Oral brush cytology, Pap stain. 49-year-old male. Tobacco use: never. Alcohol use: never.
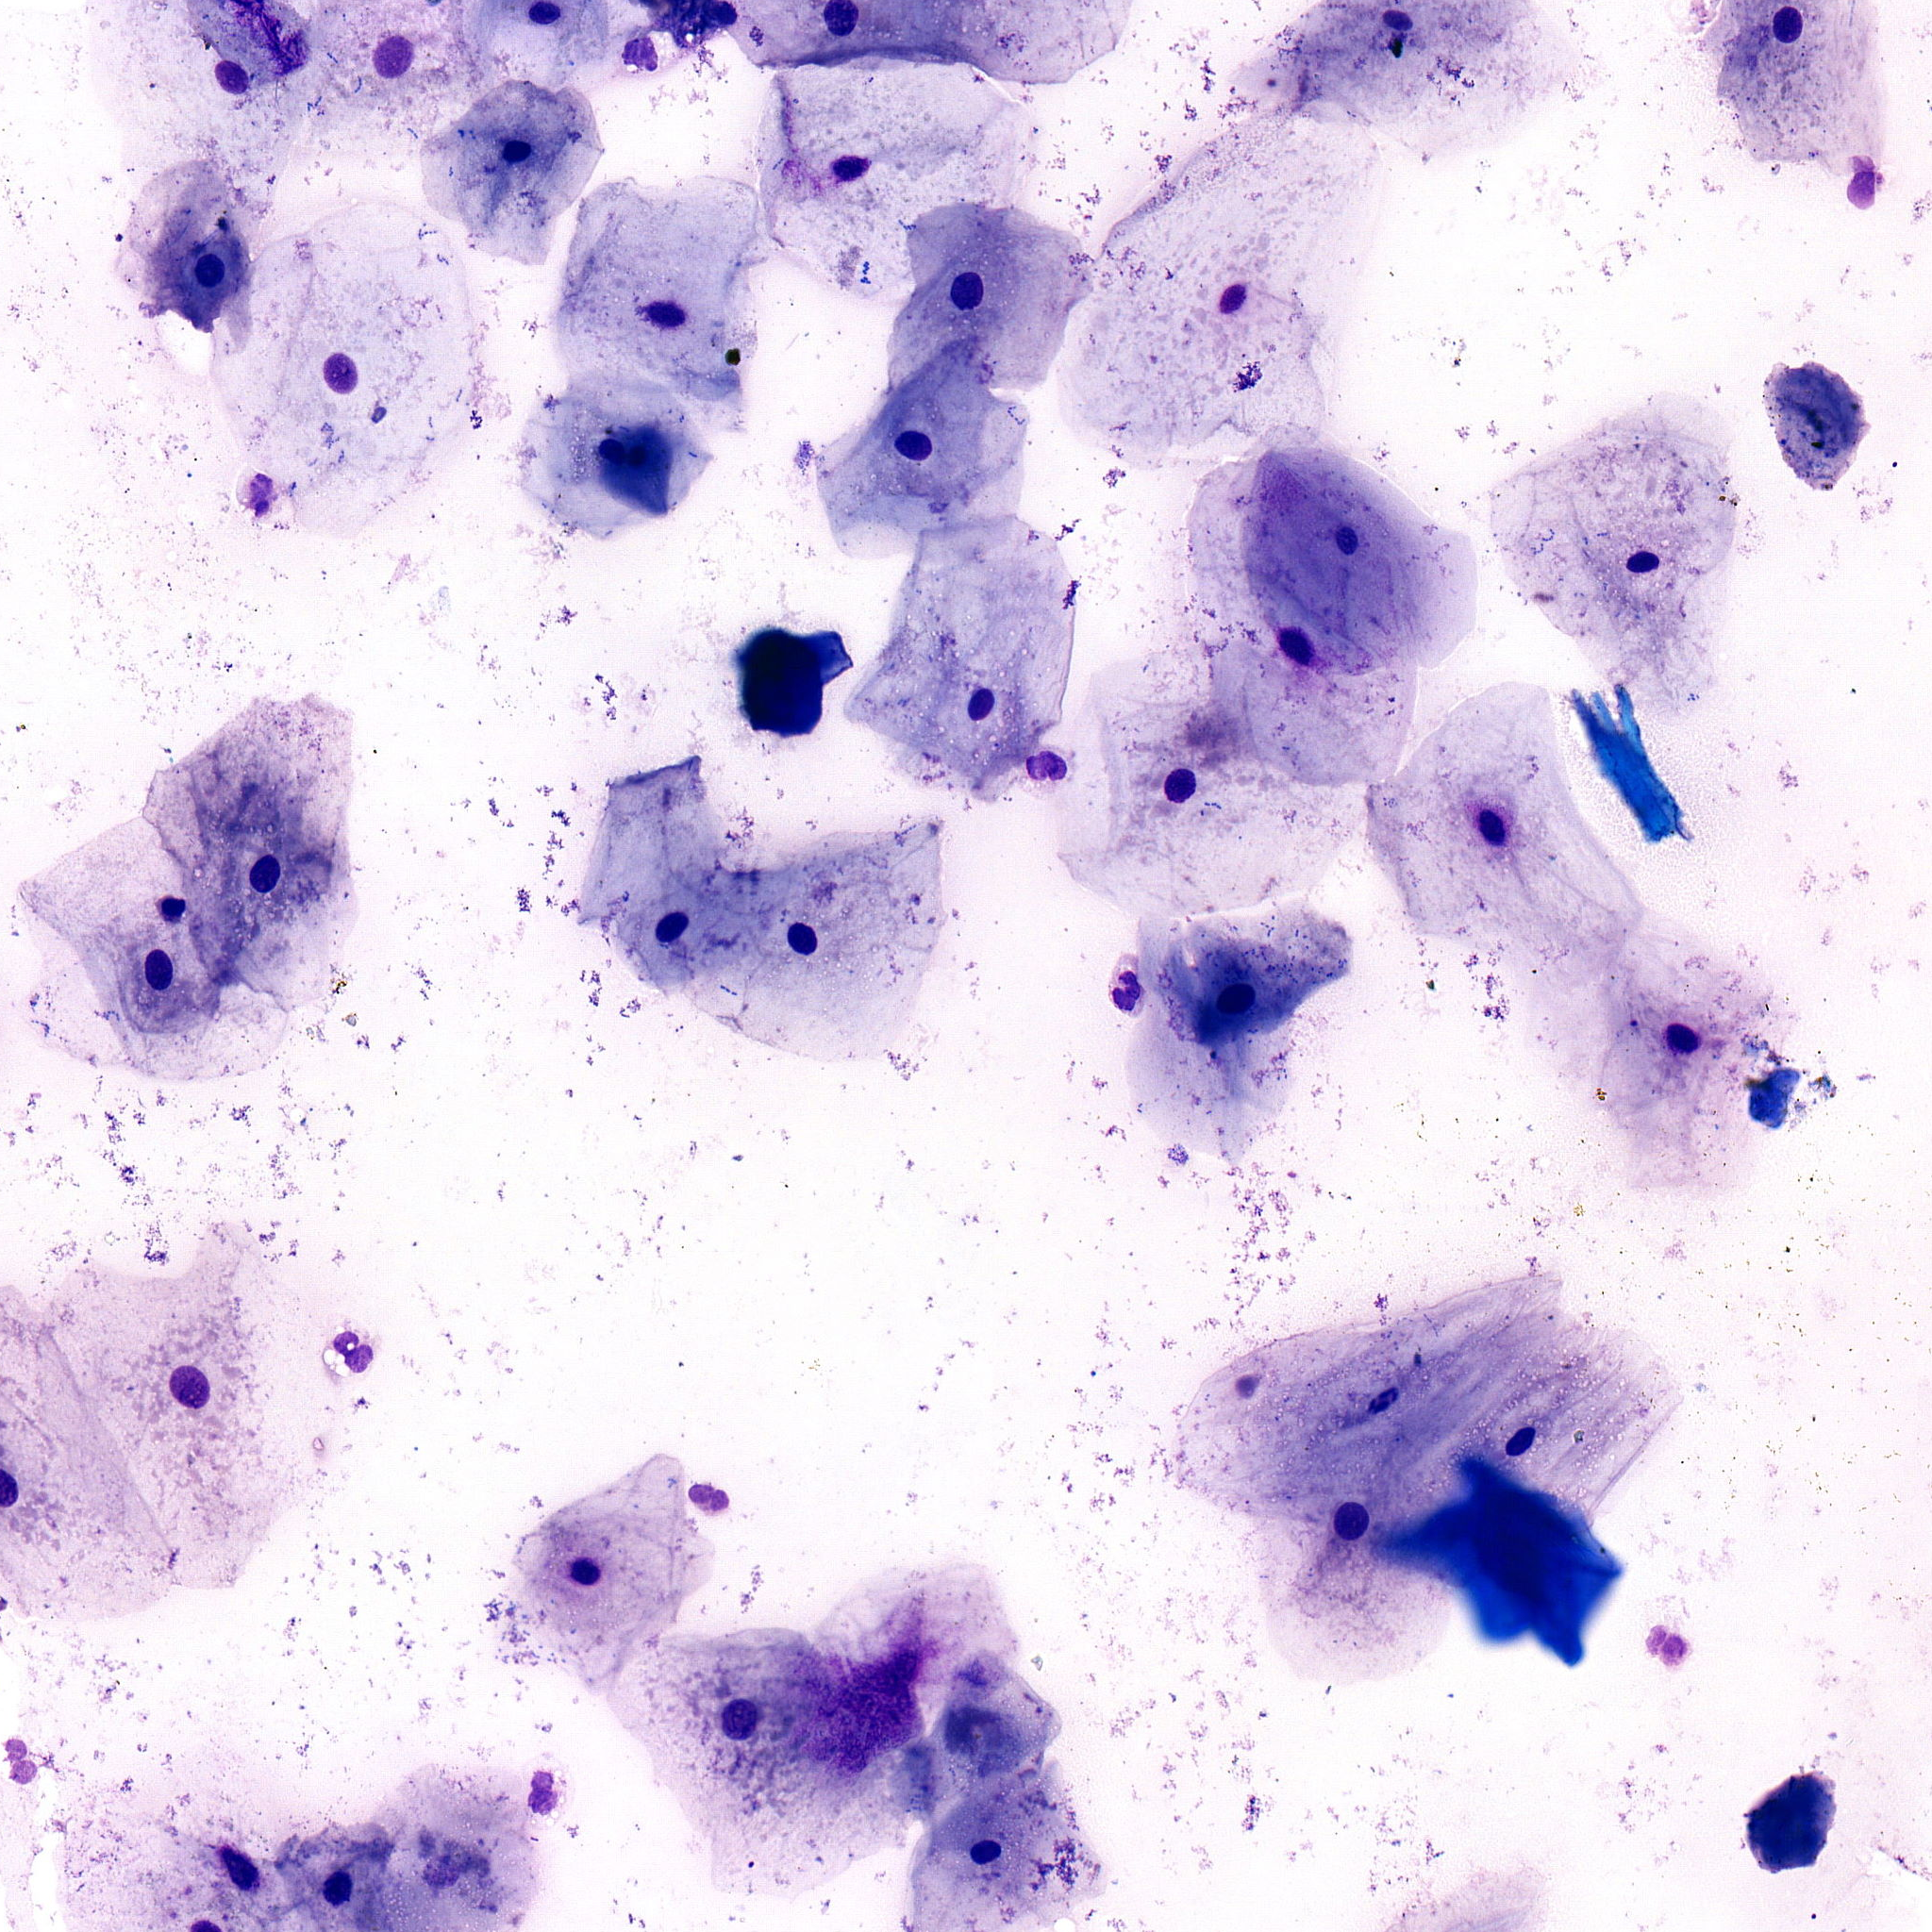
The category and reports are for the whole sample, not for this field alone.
Sample category I (scale I to IV): normal or benign squamous epithelial cells, no cytological atypia.
Original report on the patient: Normal.
Later read of this slide: NILM.
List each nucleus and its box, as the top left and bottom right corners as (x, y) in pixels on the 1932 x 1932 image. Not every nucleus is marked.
Nuclei: (527, 2), (559, 25); (824, 0), (858, 36); (1382, 10), (1413, 31); (1774, 6), (1803, 42); (374, 35), (415, 78); (214, 61), (249, 93); (502, 141), (532, 163); (831, 154), (869, 180); (195, 255), (224, 286); (952, 273), (983, 308); (1220, 284), (1247, 315); (644, 301), (684, 325); (323, 352), (358, 392); (894, 431), (932, 461); (1336, 526), (1358, 557); (1626, 551), (1659, 574); (1278, 627), (1315, 666); (967, 688), (995, 722); (1165, 768), (1197, 803); (1478, 809), (1506, 844); (250, 854), (281, 891); (160, 898), (186, 924); (657, 911), (690, 941); (787, 922), (817, 955); (145, 949), (173, 991); (1216, 984), (1256, 1014); (1666, 1024), (1701, 1053); (169, 1365), (210, 1409); (1370, 1388), (1398, 1413); (1506, 1427), (1535, 1457); (1336, 1502), (1369, 1540); (571, 1558), (601, 1584); (721, 1699), (758, 1740); (970, 1840), (1001, 1864); (222, 1848), (257, 1889); (324, 1871), (353, 1907)